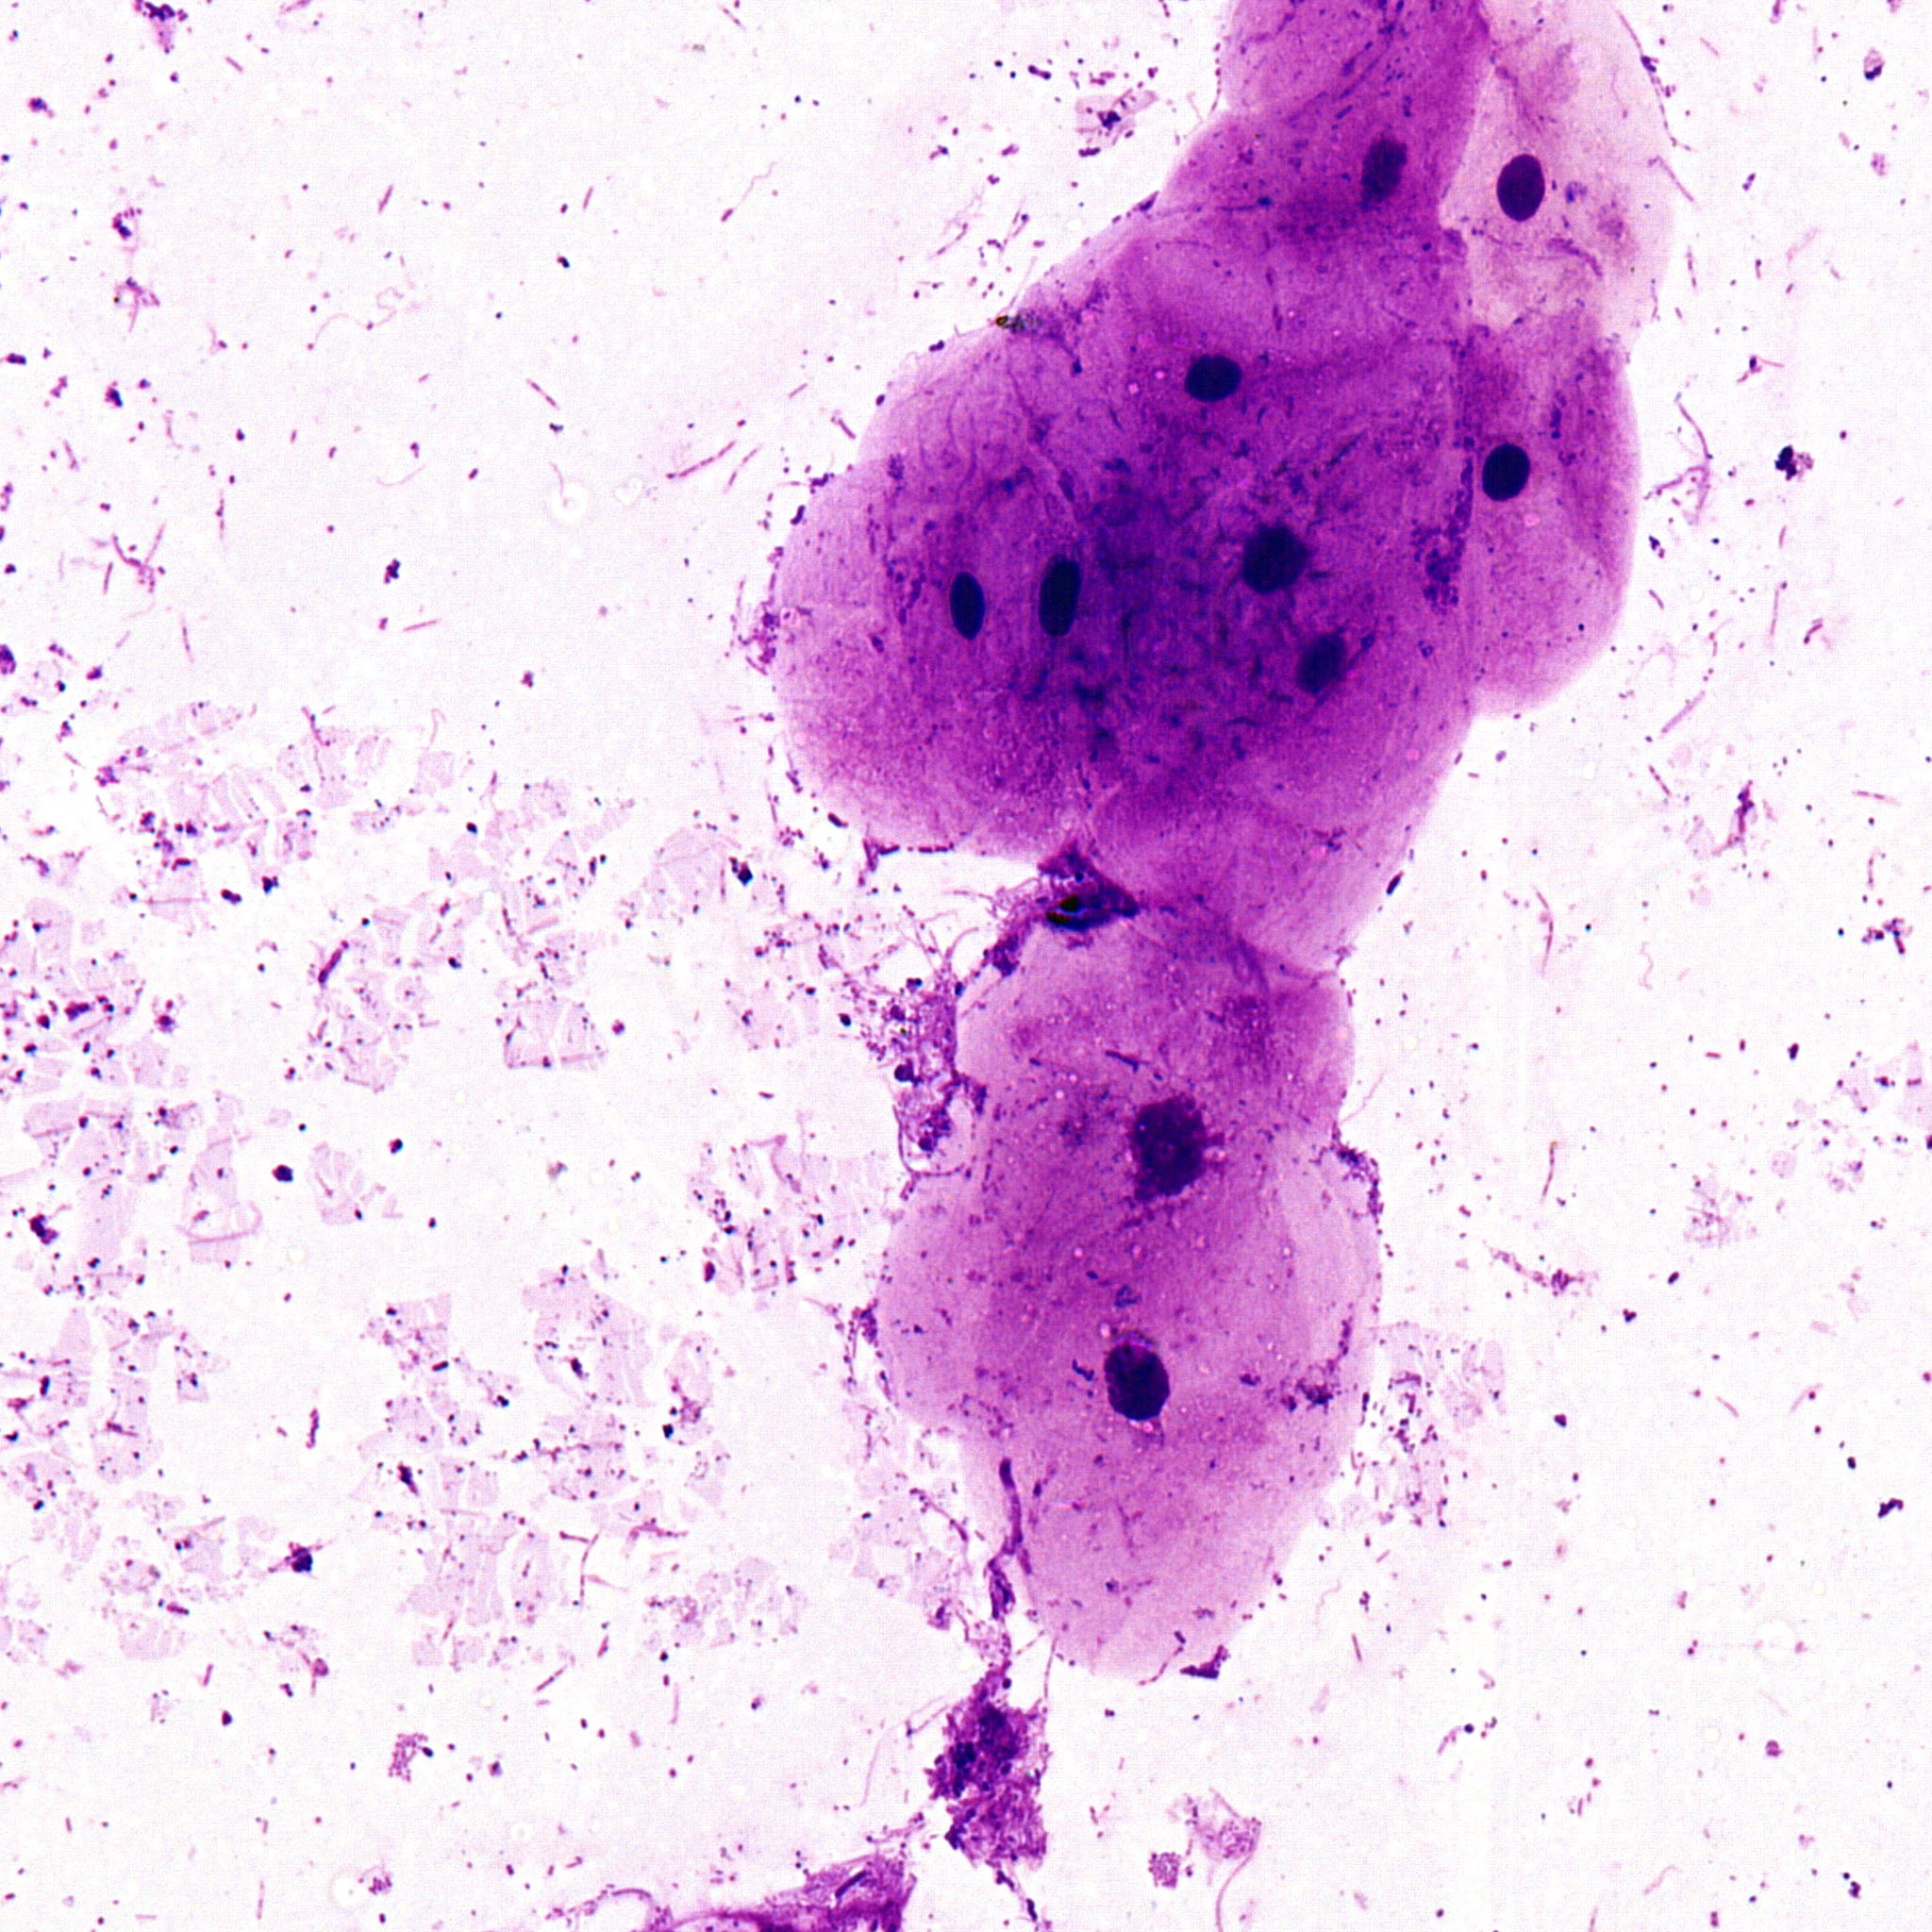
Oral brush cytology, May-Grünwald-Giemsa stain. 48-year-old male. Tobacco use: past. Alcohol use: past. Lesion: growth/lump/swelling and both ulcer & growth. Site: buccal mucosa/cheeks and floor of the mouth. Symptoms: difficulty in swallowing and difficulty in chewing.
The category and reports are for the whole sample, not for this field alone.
Cytological category of the sample: I of IV, normal or benign squamous epithelial cells, no cytological atypia.
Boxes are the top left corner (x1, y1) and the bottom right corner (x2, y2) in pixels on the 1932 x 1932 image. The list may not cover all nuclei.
Nuclei: x1=1360, y1=138, x2=1407, y2=203; x1=1496, y1=154, x2=1545, y2=221; x1=1185, y1=355, x2=1241, y2=401; x1=1481, y1=443, x2=1530, y2=500; x1=1241, y1=523, x2=1308, y2=593; x1=1038, y1=557, x2=1080, y2=637; x1=949, y1=572, x2=985, y2=640; x1=1295, y1=630, x2=1348, y2=694; x1=1129, y1=1094, x2=1209, y2=1200; x1=1104, y1=1341, x2=1170, y2=1421
Original report on the patient: Normal.
Later read of this slide: Normal.